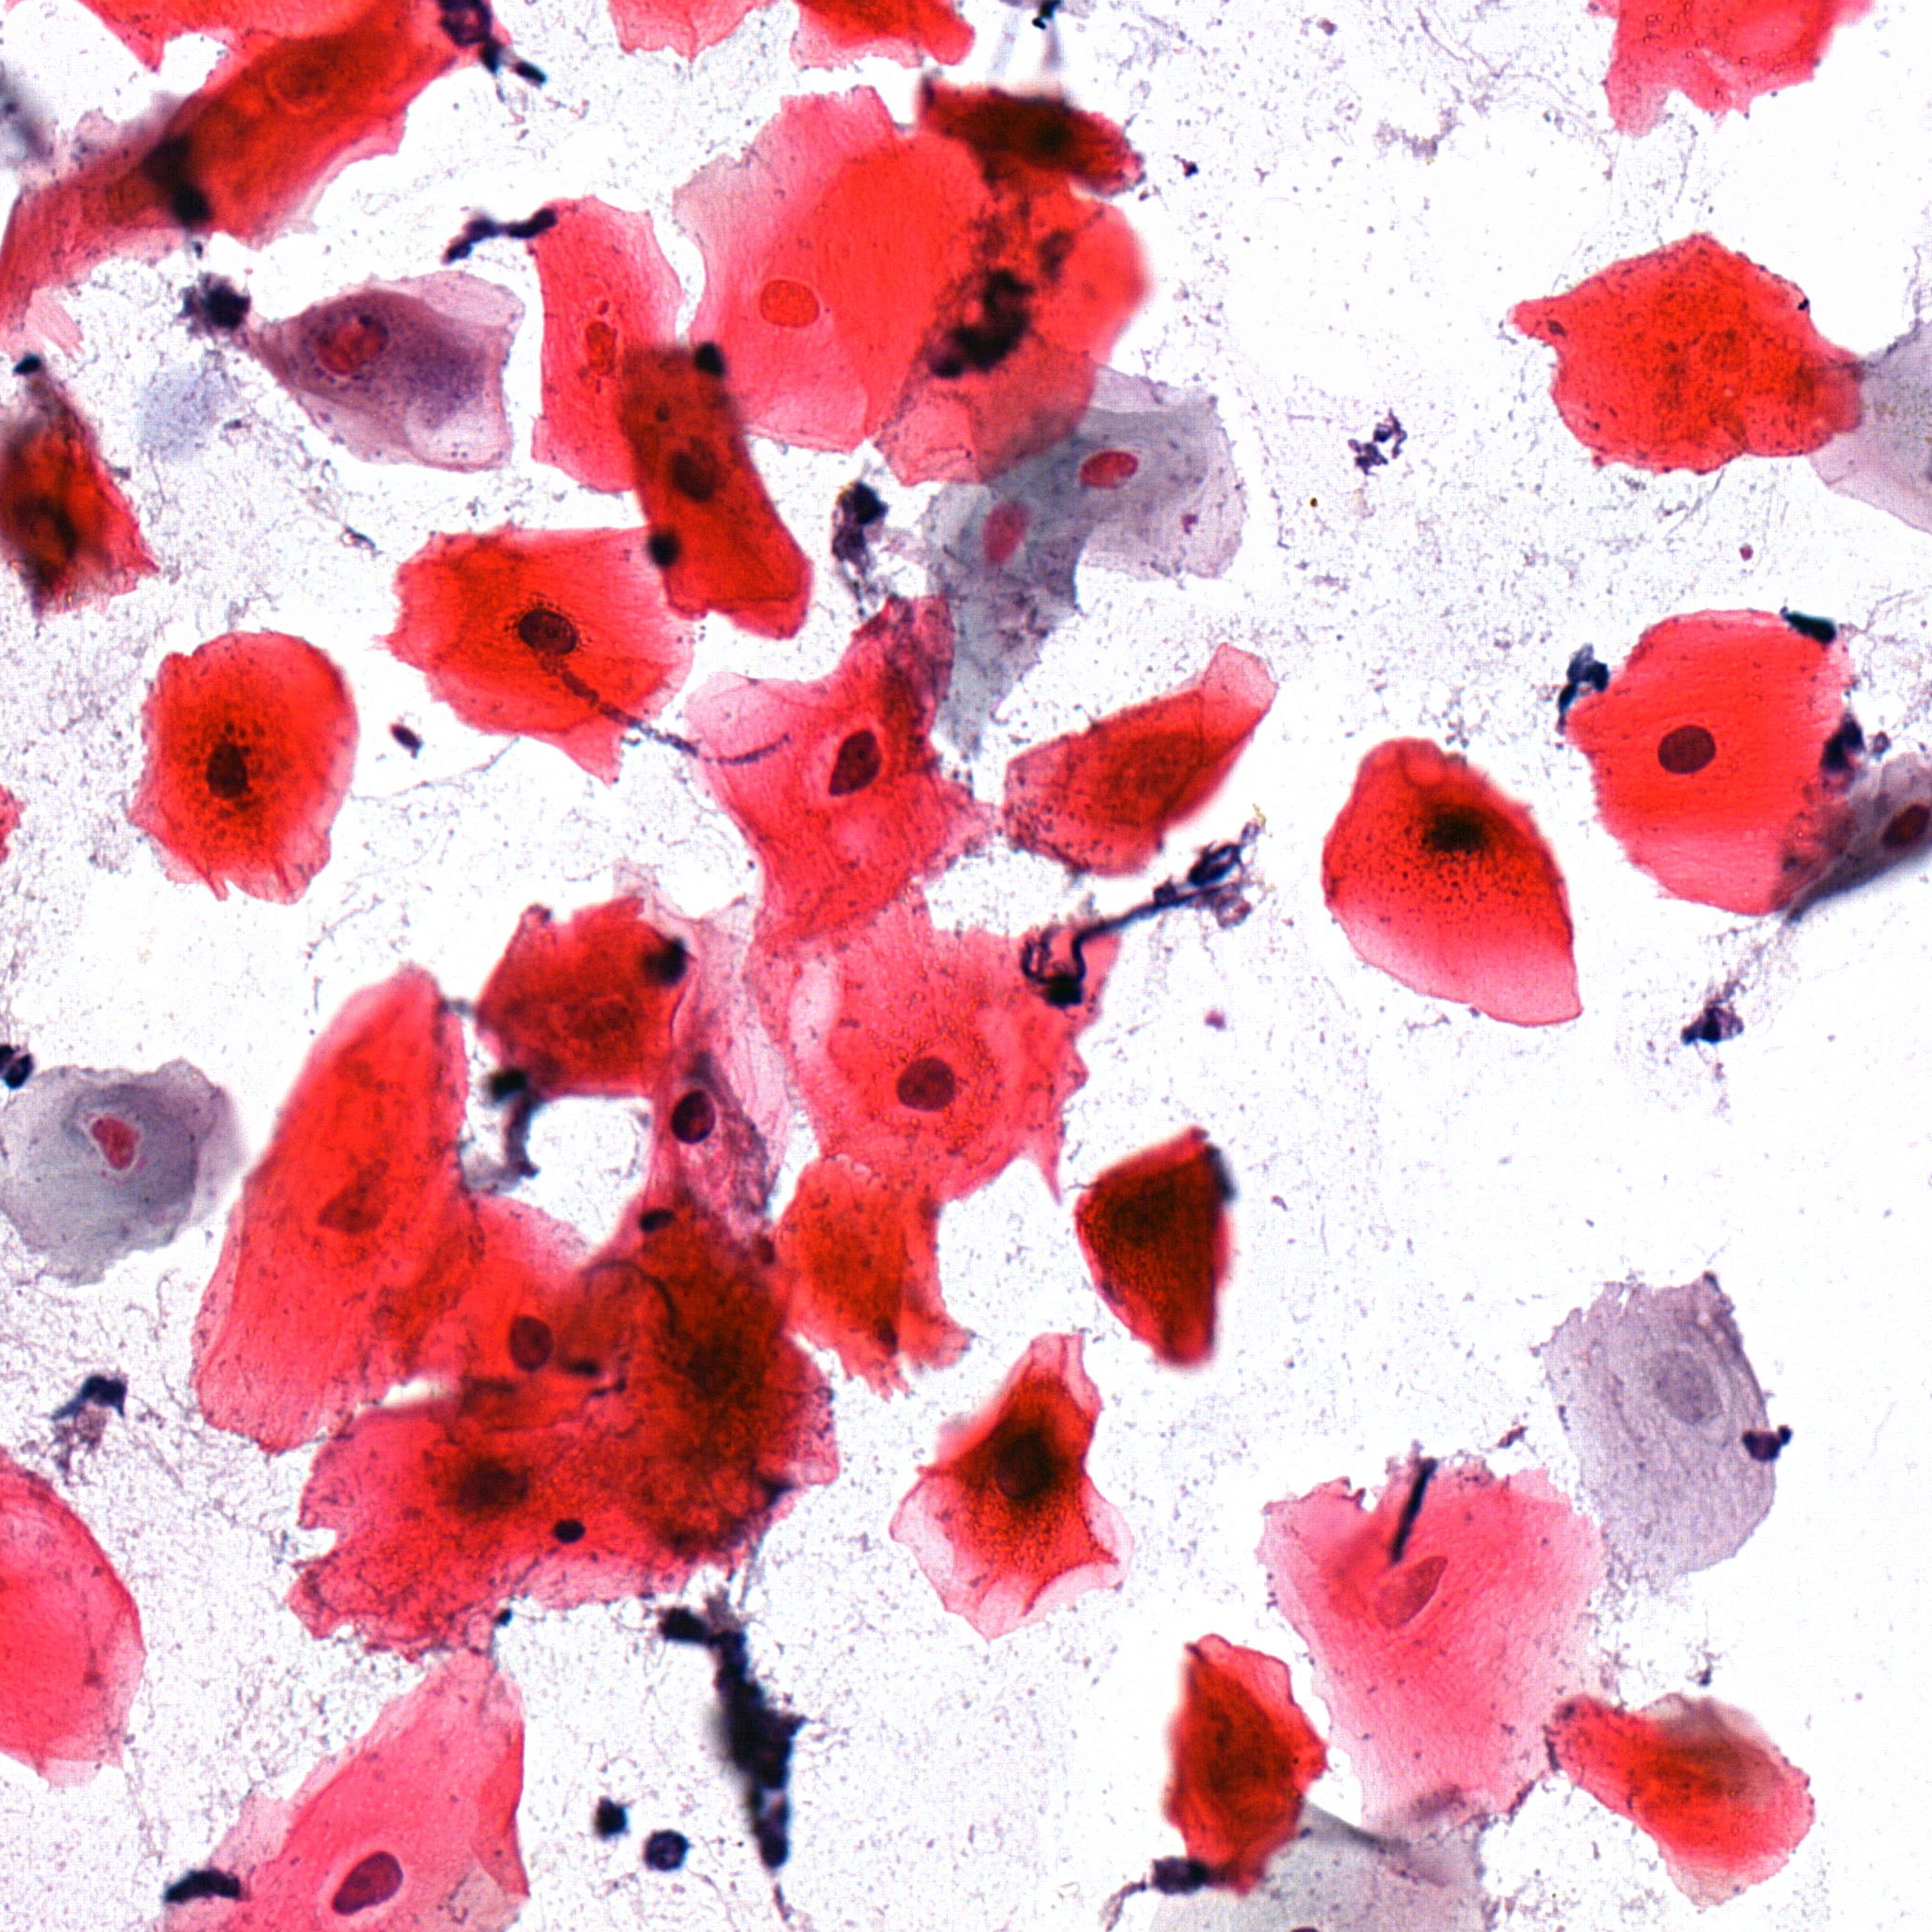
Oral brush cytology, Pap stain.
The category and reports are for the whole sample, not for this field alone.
Cytological category of the sample: II or III of IV, changes from mild to suspicious, short of a definite malignant diagnosis.
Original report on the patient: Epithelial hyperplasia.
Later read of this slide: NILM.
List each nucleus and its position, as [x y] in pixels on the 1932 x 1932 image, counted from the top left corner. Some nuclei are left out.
Nuclei: [789 302]; [351 344]; [602 347]; [1109 470]; [692 475]; [1005 532]; [547 632]; [1686 749]; [854 762]; [227 772]; [1459 834]; [667 962]; [925 1082]; [692 1117]; [114 1143]; [355 1197]; [1141 1217]; [531 1343]; [1681 1387]; [1019 1469]; [570 1531]; [1413 1591]; [367 1882]